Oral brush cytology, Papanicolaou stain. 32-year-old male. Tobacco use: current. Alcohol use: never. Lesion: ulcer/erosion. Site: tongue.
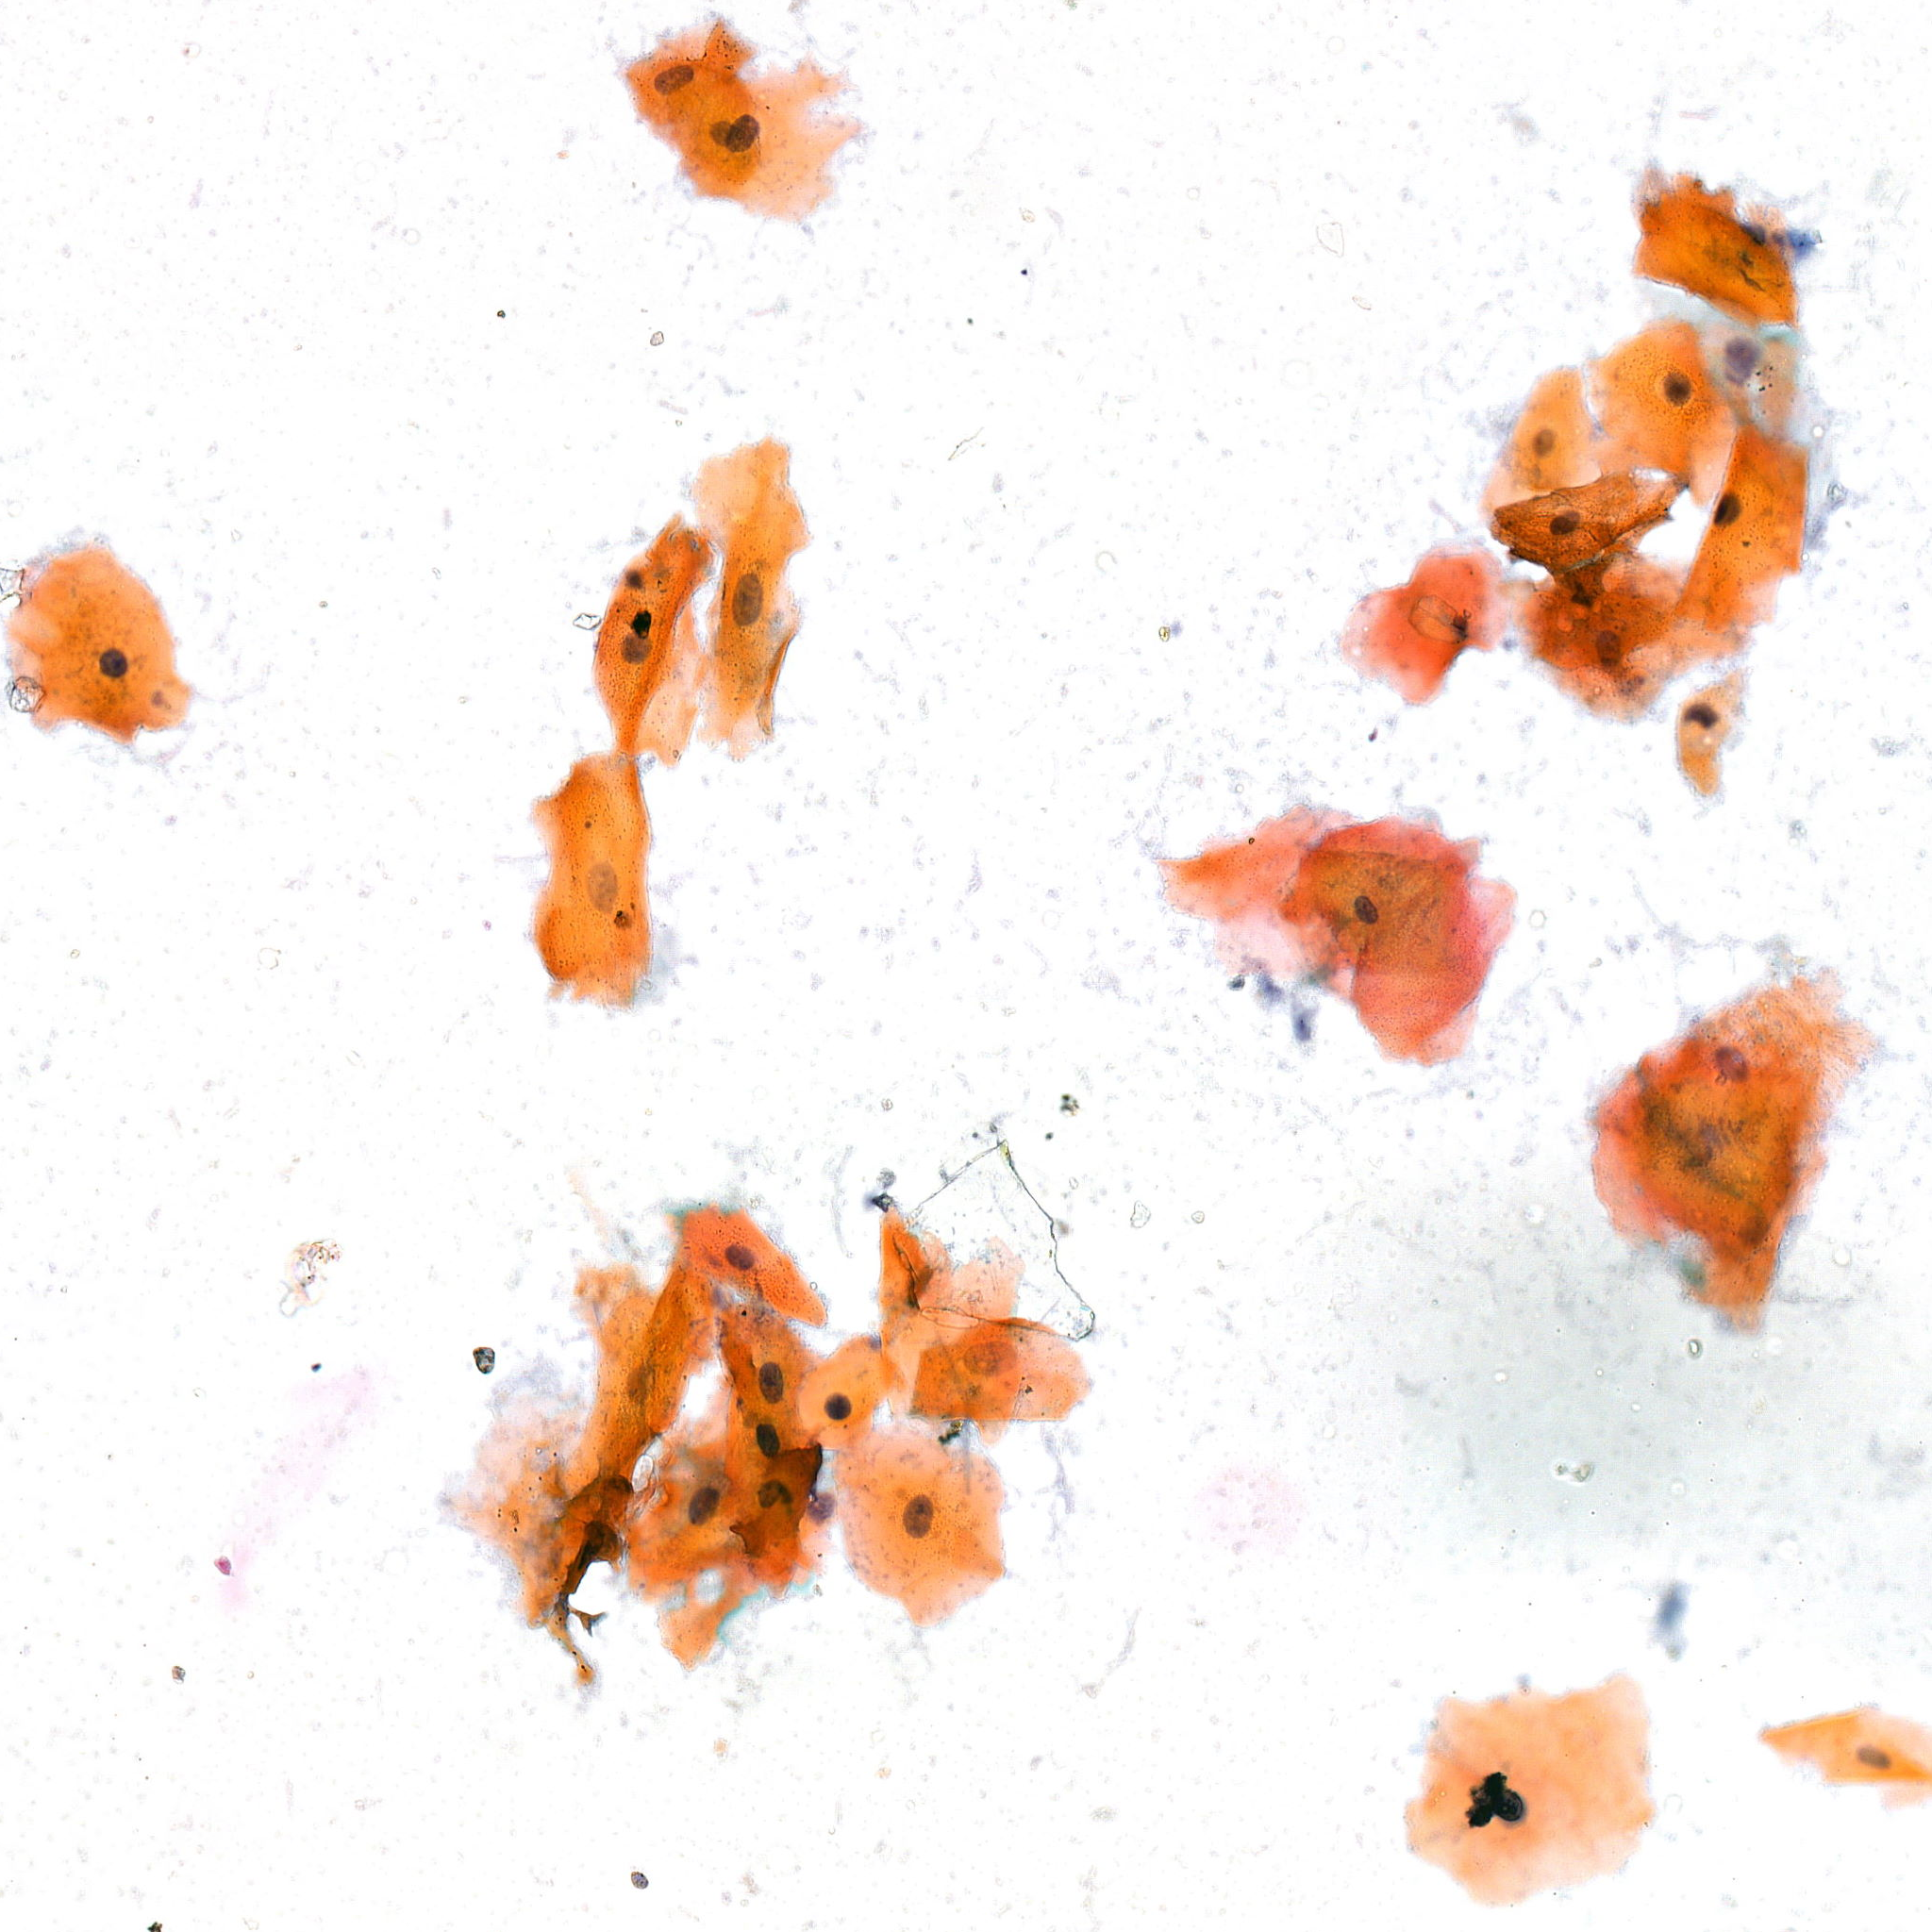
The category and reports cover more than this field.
Cytological category of the sample: I of IV, normal or benign squamous epithelial cells, no cytological atypia.
Patient's initial cytology report: Normal.
Review of this slide: NILM.
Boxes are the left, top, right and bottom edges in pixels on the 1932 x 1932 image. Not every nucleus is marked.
Nuclei: left=654, top=64, right=694, bottom=95; left=727, top=115, right=758, bottom=151; left=1664, top=375, right=1690, bottom=405; left=1535, top=428, right=1555, bottom=457; left=1715, top=493, right=1740, bottom=526; left=1549, top=509, right=1580, bottom=537; left=732, top=574, right=762, bottom=625; left=622, top=633, right=652, bottom=663; left=1594, top=629, right=1621, bottom=667; left=98, top=646, right=127, bottom=678; left=587, top=862, right=617, bottom=913; left=1354, top=896, right=1377, bottom=923; left=1713, top=1047, right=1748, bottom=1083; left=724, top=1245, right=755, bottom=1270; left=964, top=1341, right=1017, bottom=1374; left=758, top=1362, right=783, bottom=1404; left=824, top=1392, right=851, bottom=1421; left=756, top=1424, right=778, bottom=1457; left=759, top=1482, right=780, bottom=1507; left=687, top=1487, right=719, bottom=1527; left=904, top=1493, right=931, bottom=1540; left=1857, top=1746, right=1890, bottom=1768